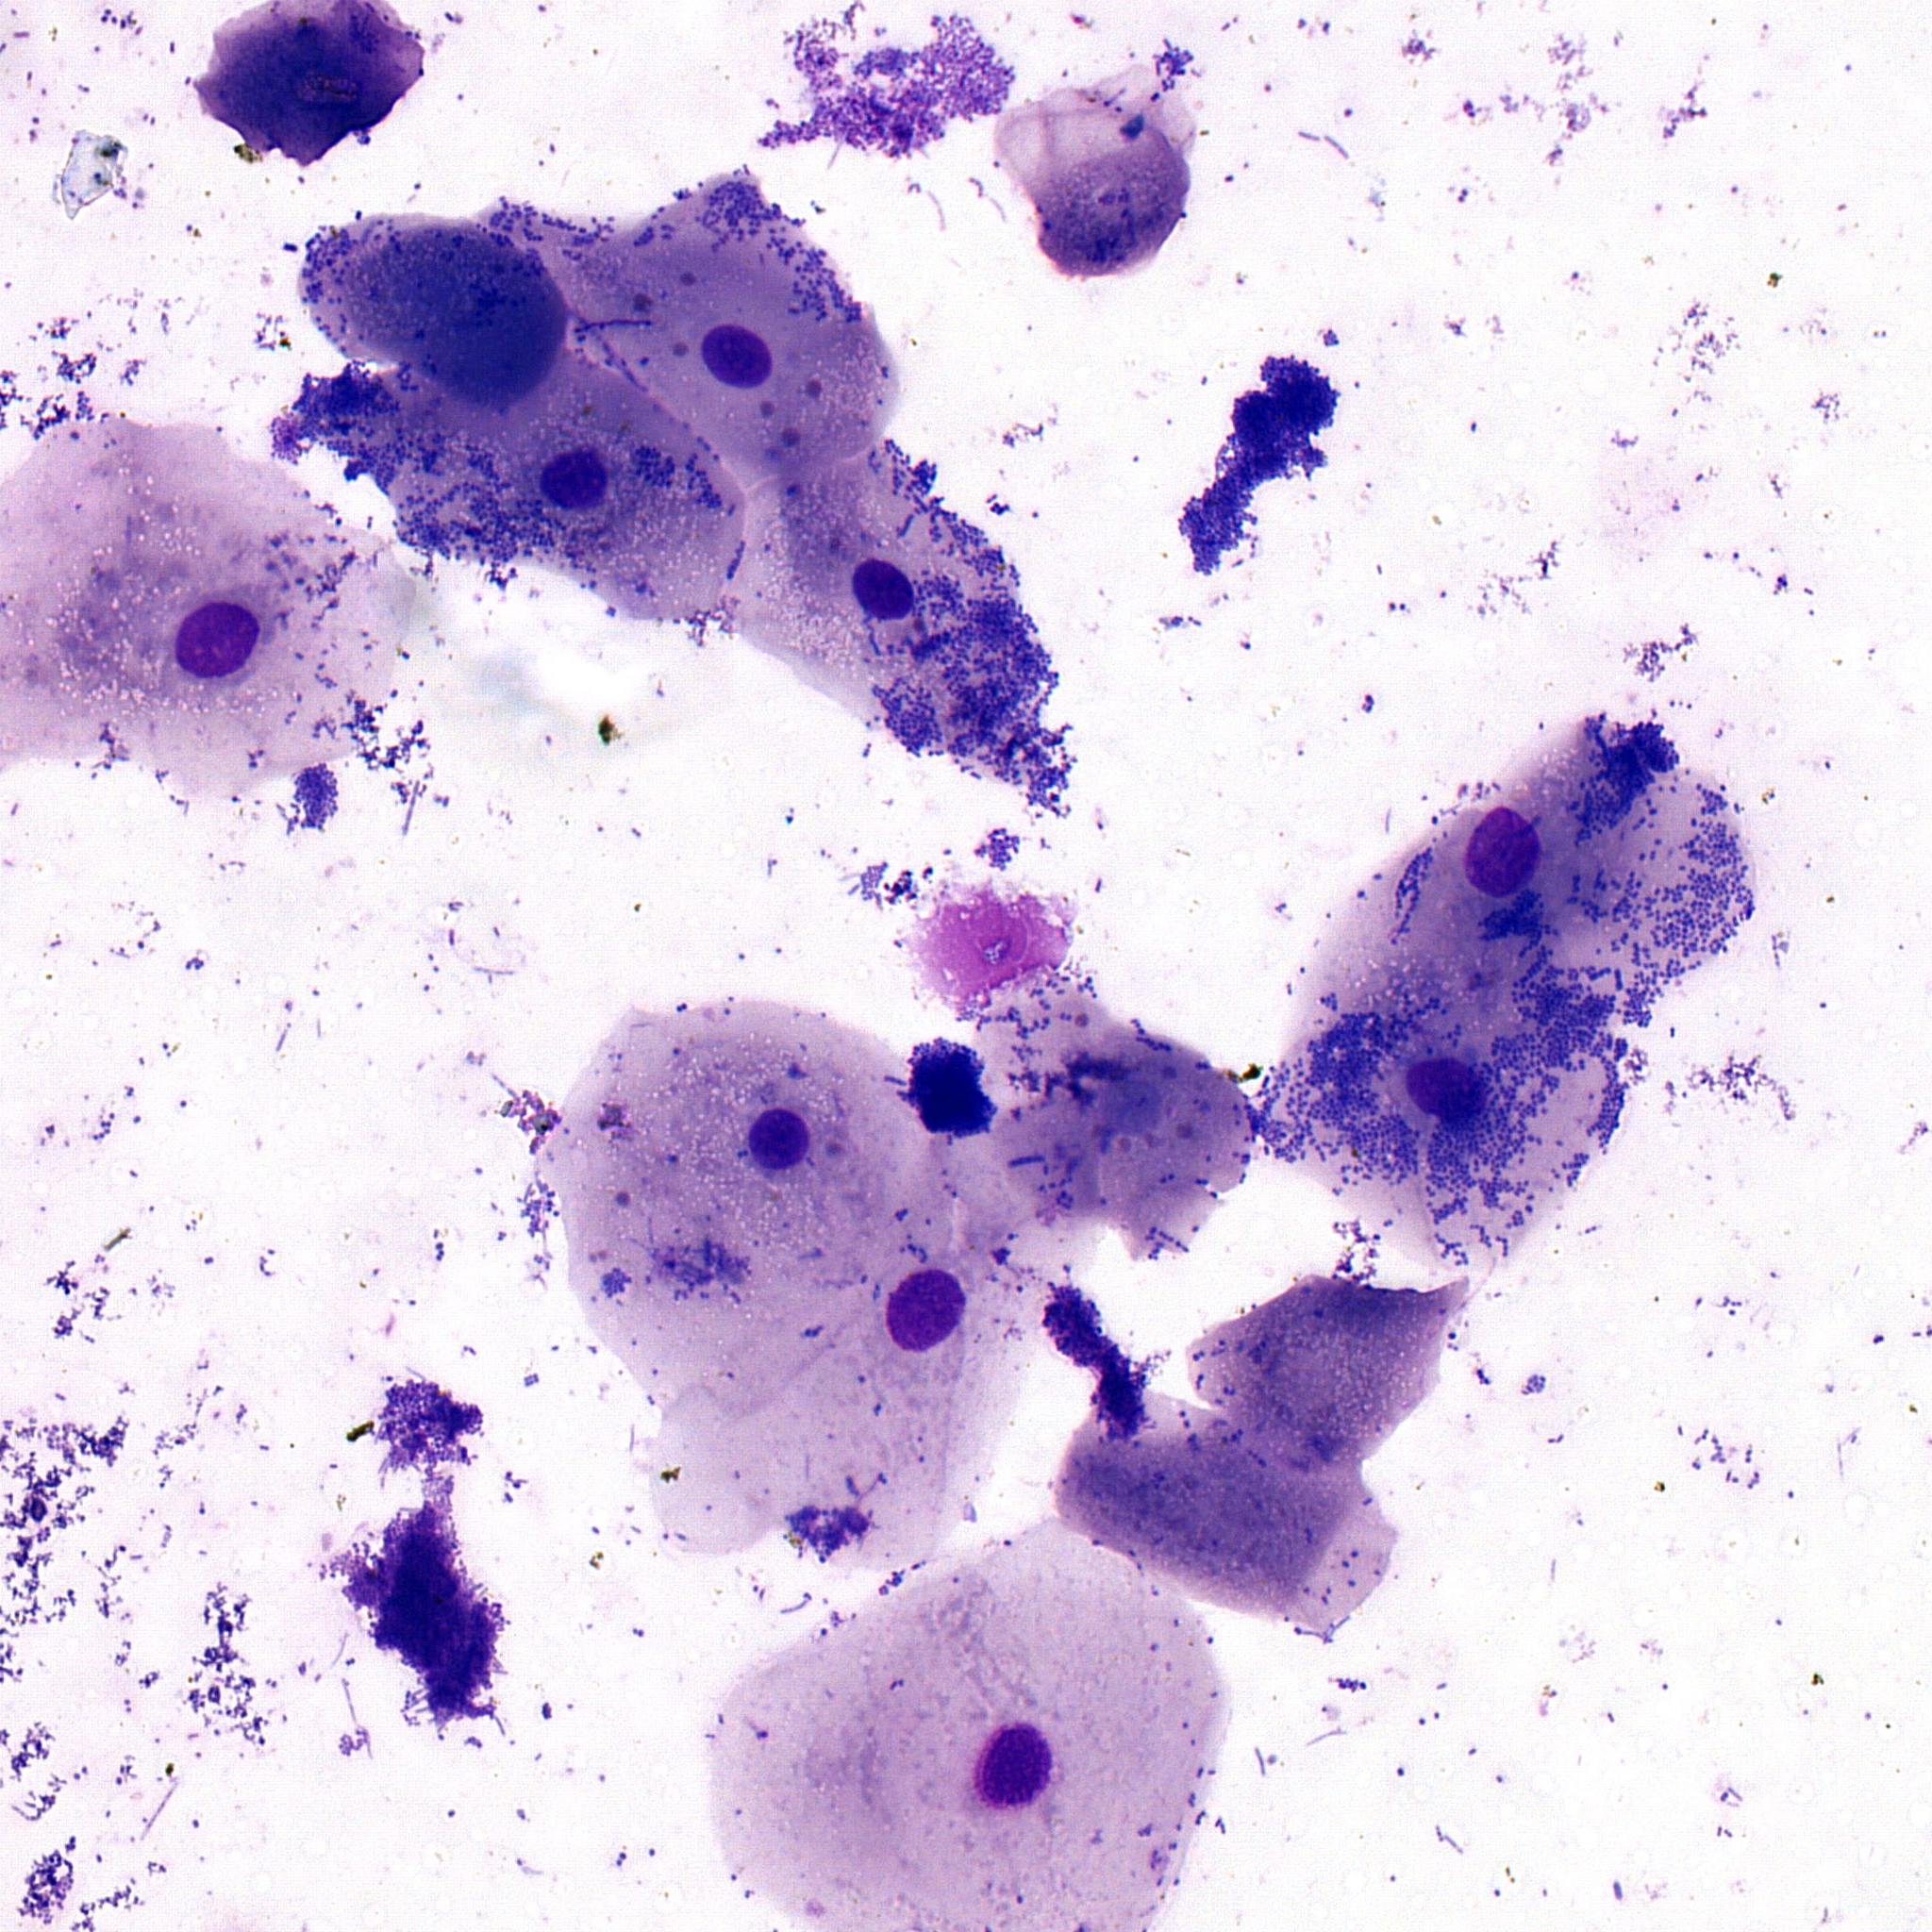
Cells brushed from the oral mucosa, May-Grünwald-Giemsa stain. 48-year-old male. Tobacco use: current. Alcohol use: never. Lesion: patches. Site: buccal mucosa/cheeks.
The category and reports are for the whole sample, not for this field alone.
Cytological category of the sample: I of IV, normal or benign squamous epithelial cells, no cytological atypia.
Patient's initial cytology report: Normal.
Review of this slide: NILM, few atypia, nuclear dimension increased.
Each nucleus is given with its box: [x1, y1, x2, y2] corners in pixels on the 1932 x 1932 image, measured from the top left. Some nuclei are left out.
Nuclei: [701, 325, 772, 388]; [540, 447, 608, 510]; [852, 558, 914, 620]; [175, 601, 259, 677]; [1463, 807, 1540, 896]; [1406, 1056, 1483, 1124]; [1102, 1082, 1161, 1135]; [746, 1108, 809, 1170]; [886, 1269, 965, 1351]; [974, 1724, 1052, 1807]